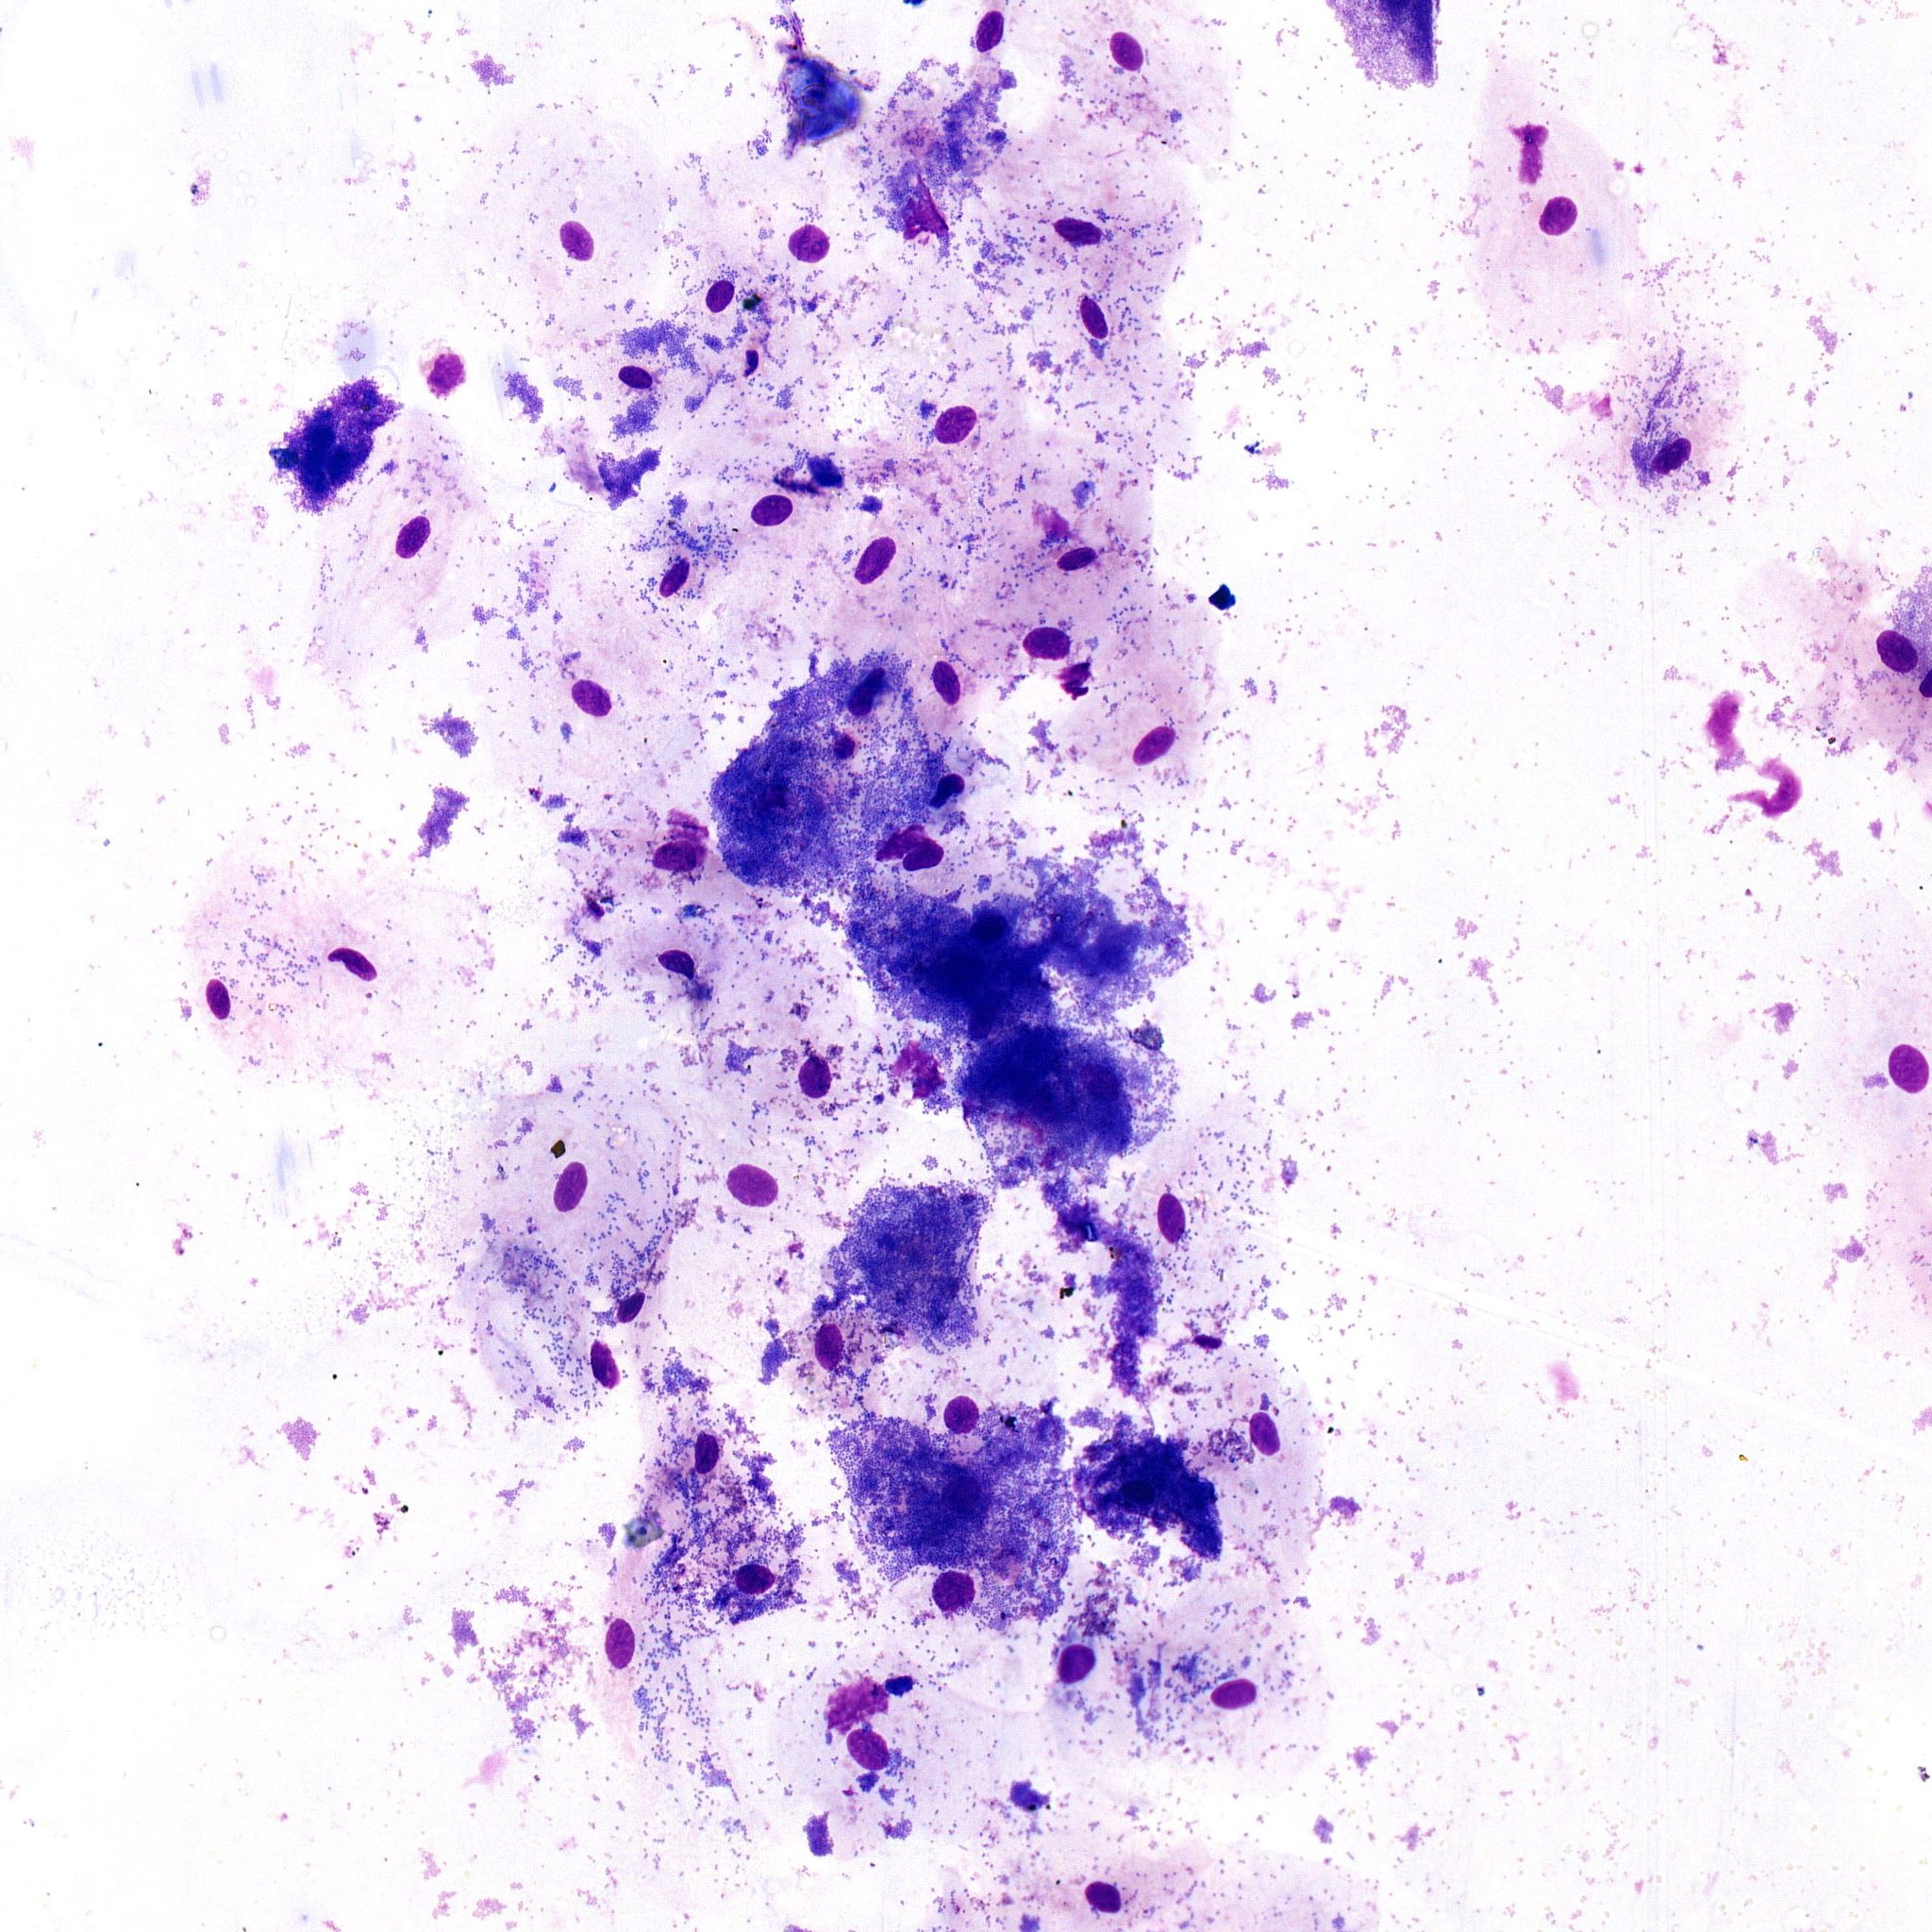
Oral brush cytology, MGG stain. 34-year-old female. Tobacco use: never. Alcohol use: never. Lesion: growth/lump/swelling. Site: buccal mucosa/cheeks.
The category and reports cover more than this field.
Sample category I (scale I to IV): normal or benign squamous epithelial cells, no cytological atypia.
Patient's initial cytology report: Mild lymphocytic infiltrate.
Review of this slide: Normal.
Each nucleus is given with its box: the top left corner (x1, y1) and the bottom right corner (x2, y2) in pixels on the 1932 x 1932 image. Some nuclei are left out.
Nuclei: x1=1108, y1=30, x2=1142, y2=71; x1=1540, y1=197, x2=1576, y2=234; x1=1052, y1=216, x2=1101, y2=244; x1=558, y1=219, x2=593, y2=260; x1=787, y1=225, x2=828, y2=261; x1=707, y1=281, x2=734, y2=313; x1=1079, y1=296, x2=1108, y2=340; x1=619, y1=366, x2=653, y2=389; x1=933, y1=405, x2=977, y2=442; x1=1652, y1=439, x2=1690, y2=473; x1=750, y1=492, x2=792, y2=528; x1=394, y1=514, x2=429, y2=558; x1=1057, y1=547, x2=1095, y2=571; x1=853, y1=537, x2=894, y2=584; x1=658, y1=561, x2=690, y2=596; x1=1022, y1=625, x2=1070, y2=658; x1=1876, y1=631, x2=1918, y2=673; x1=932, y1=662, x2=959, y2=704; x1=850, y1=670, x2=884, y2=713; x1=570, y1=678, x2=611, y2=717; x1=1131, y1=724, x2=1174, y2=763; x1=832, y1=734, x2=856, y2=761; x1=653, y1=841, x2=695, y2=871; x1=903, y1=843, x2=943, y2=870; x1=971, y1=916, x2=1007, y2=939; x1=658, y1=950, x2=694, y2=979; x1=207, y1=980, x2=229, y2=1018; x1=799, y1=1055, x2=832, y2=1098; x1=1084, y1=1064, x2=1120, y2=1100; x1=725, y1=1163, x2=779, y2=1207; x1=554, y1=1161, x2=589, y2=1211; x1=1157, y1=1196, x2=1185, y2=1242; x1=815, y1=1323, x2=843, y2=1371; x1=590, y1=1340, x2=621, y2=1388; x1=942, y1=1395, x2=979, y2=1433; x1=1249, y1=1412, x2=1279, y2=1455; x1=696, y1=1434, x2=717, y2=1473; x1=1124, y1=1482, x2=1155, y2=1501; x1=732, y1=1561, x2=775, y2=1594; x1=933, y1=1571, x2=975, y2=1611; x1=603, y1=1619, x2=635, y2=1669; x1=1059, y1=1644, x2=1095, y2=1683; x1=1211, y1=1679, x2=1257, y2=1709; x1=847, y1=1729, x2=890, y2=1771; x1=1084, y1=1881, x2=1121, y2=1912